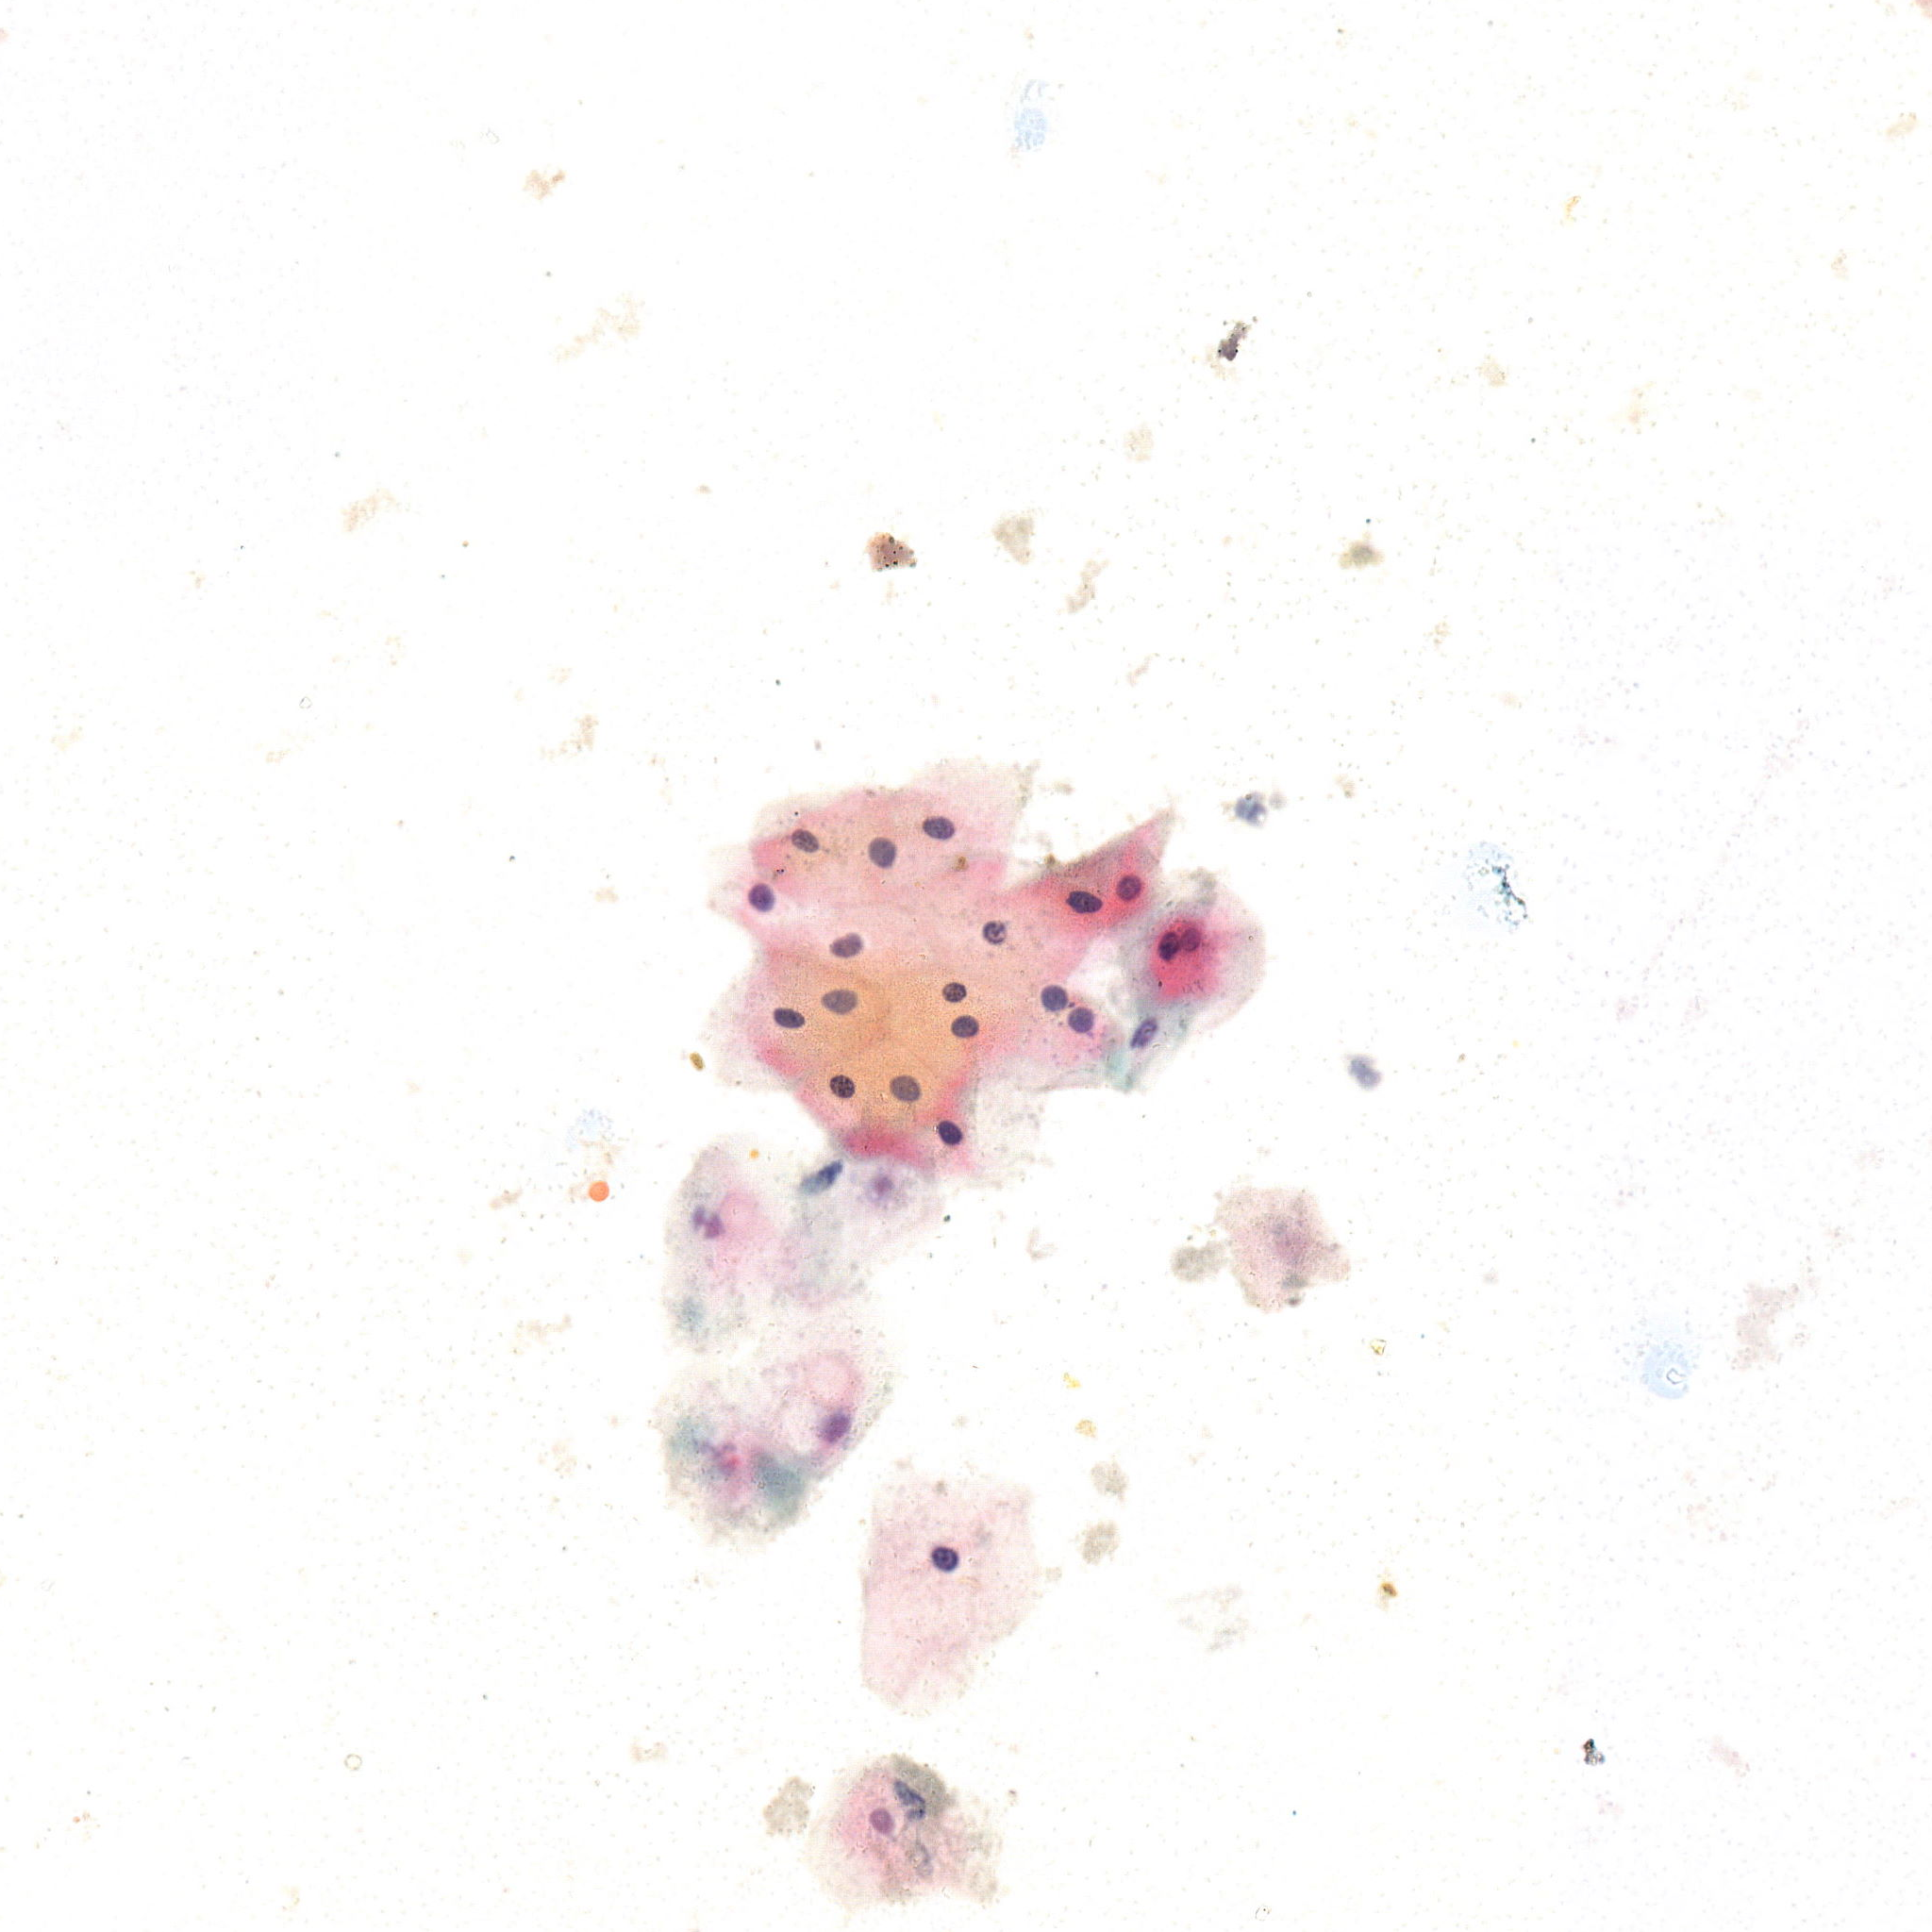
Oral brush cytology, Papanicolaou stain.
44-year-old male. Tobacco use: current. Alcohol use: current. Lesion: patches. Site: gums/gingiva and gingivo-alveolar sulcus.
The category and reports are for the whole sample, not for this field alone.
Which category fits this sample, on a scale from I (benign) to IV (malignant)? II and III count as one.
Category I: benign squamous cells without atypia.
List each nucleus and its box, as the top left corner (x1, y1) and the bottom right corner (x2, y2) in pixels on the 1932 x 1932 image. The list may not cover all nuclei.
Nuclei: x1=923, y1=816, x2=955, y2=841; x1=790, y1=827, x2=821, y2=852; x1=868, y1=836, x2=897, y2=869; x1=1117, y1=876, x2=1142, y2=901; x1=748, y1=882, x2=777, y2=912; x1=1066, y1=889, x2=1103, y2=914; x1=981, y1=920, x2=1007, y2=944; x1=831, y1=931, x2=864, y2=958; x1=1155, y1=930, x2=1182, y2=963; x1=941, y1=982, x2=967, y2=1003; x1=1040, y1=984, x2=1068, y2=1011; x1=821, y1=990, x2=858, y2=1014; x1=773, y1=1007, x2=807, y2=1029; x1=1067, y1=1005, x2=1095, y2=1034; x1=950, y1=1014, x2=978, y2=1038; x1=829, y1=1074, x2=856, y2=1099; x1=888, y1=1074, x2=923, y2=1102; x1=939, y1=1120, x2=962, y2=1144; x1=932, y1=1546, x2=959, y2=1573; x1=869, y1=1807, x2=895, y2=1834
Original report on the patient: Absence of atypical or abnormal cells.
Later read of this slide: Normal.